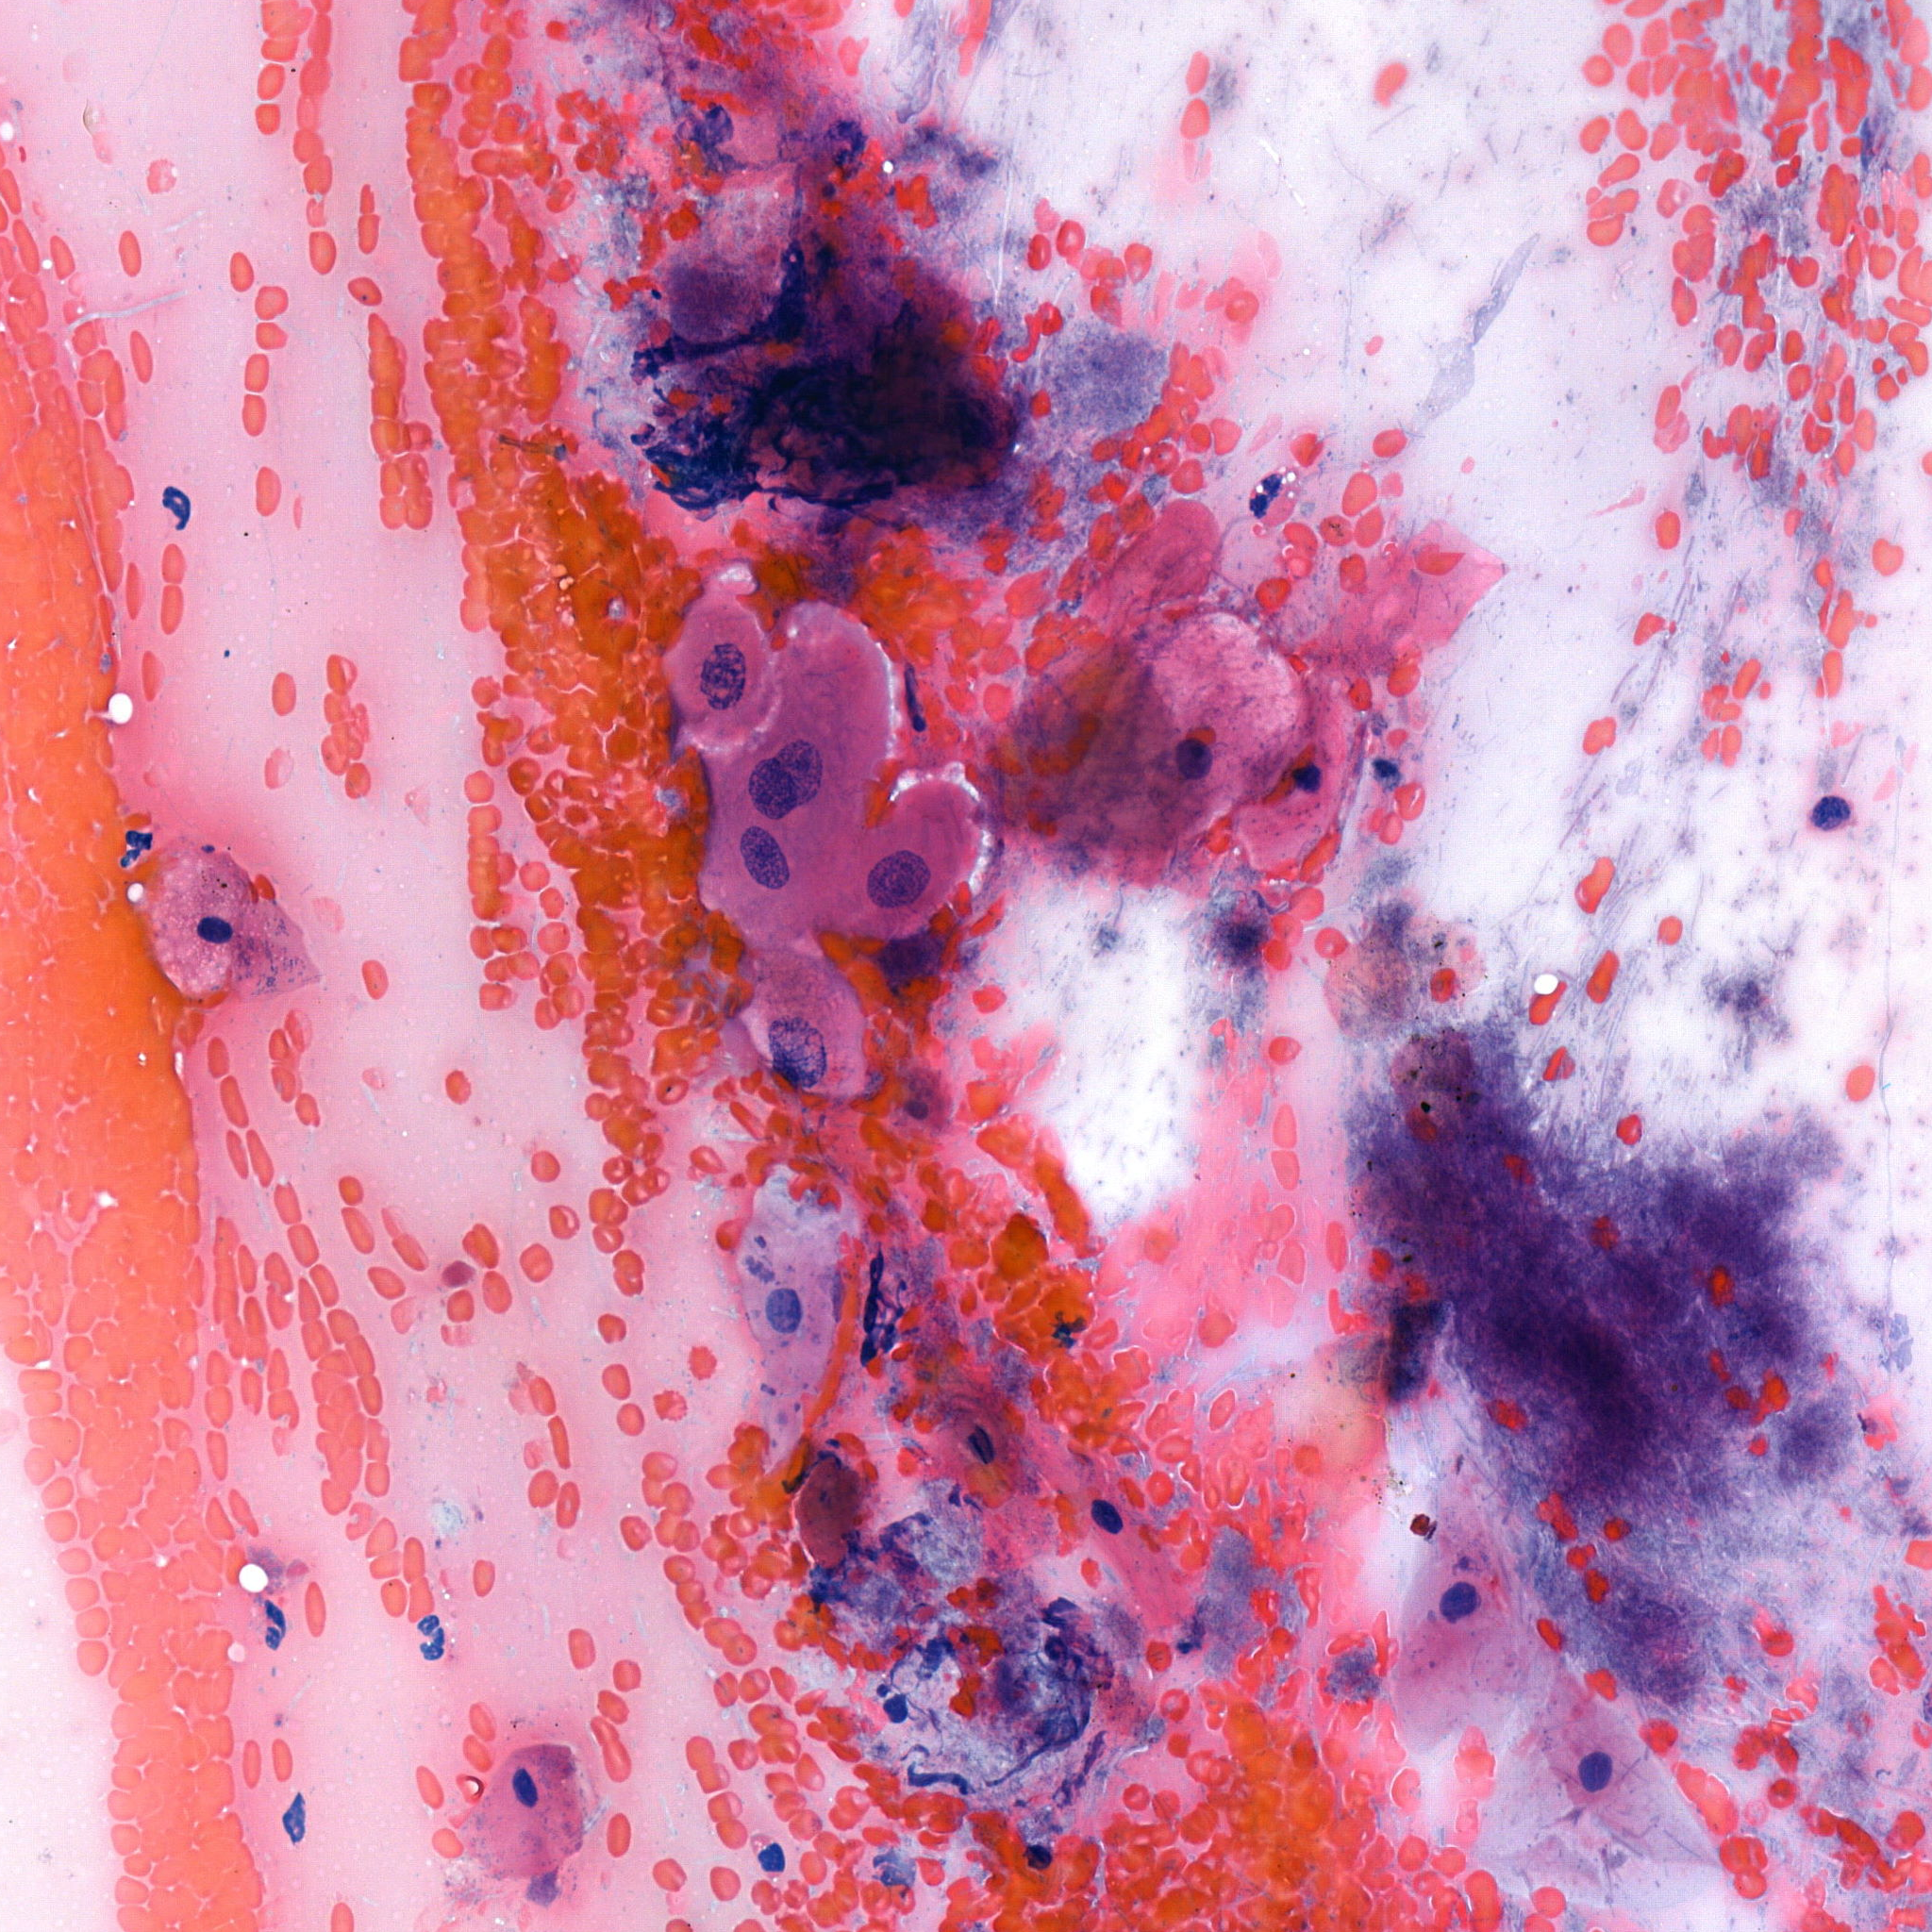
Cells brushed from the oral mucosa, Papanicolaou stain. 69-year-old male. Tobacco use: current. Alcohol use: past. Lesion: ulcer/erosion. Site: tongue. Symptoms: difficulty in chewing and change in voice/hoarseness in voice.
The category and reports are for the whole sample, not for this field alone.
Cytological category of the sample: II or III of IV, changes from mild to suspicious, short of a definite malignant diagnosis.
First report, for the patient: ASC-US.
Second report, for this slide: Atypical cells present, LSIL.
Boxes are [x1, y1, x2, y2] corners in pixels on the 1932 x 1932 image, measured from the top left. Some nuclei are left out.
Nuclei: [703, 644, 744, 709]; [1178, 741, 1212, 777]; [776, 740, 822, 805]; [1296, 765, 1320, 791]; [747, 760, 793, 819]; [740, 826, 789, 888]; [867, 852, 929, 907]; [198, 918, 231, 942]; [772, 1018, 824, 1087]; [766, 1289, 802, 1331]; [969, 1429, 993, 1464]; [1091, 1500, 1122, 1533]; [1440, 1584, 1478, 1621]; [1580, 1752, 1611, 1792]; [511, 1770, 538, 1807]